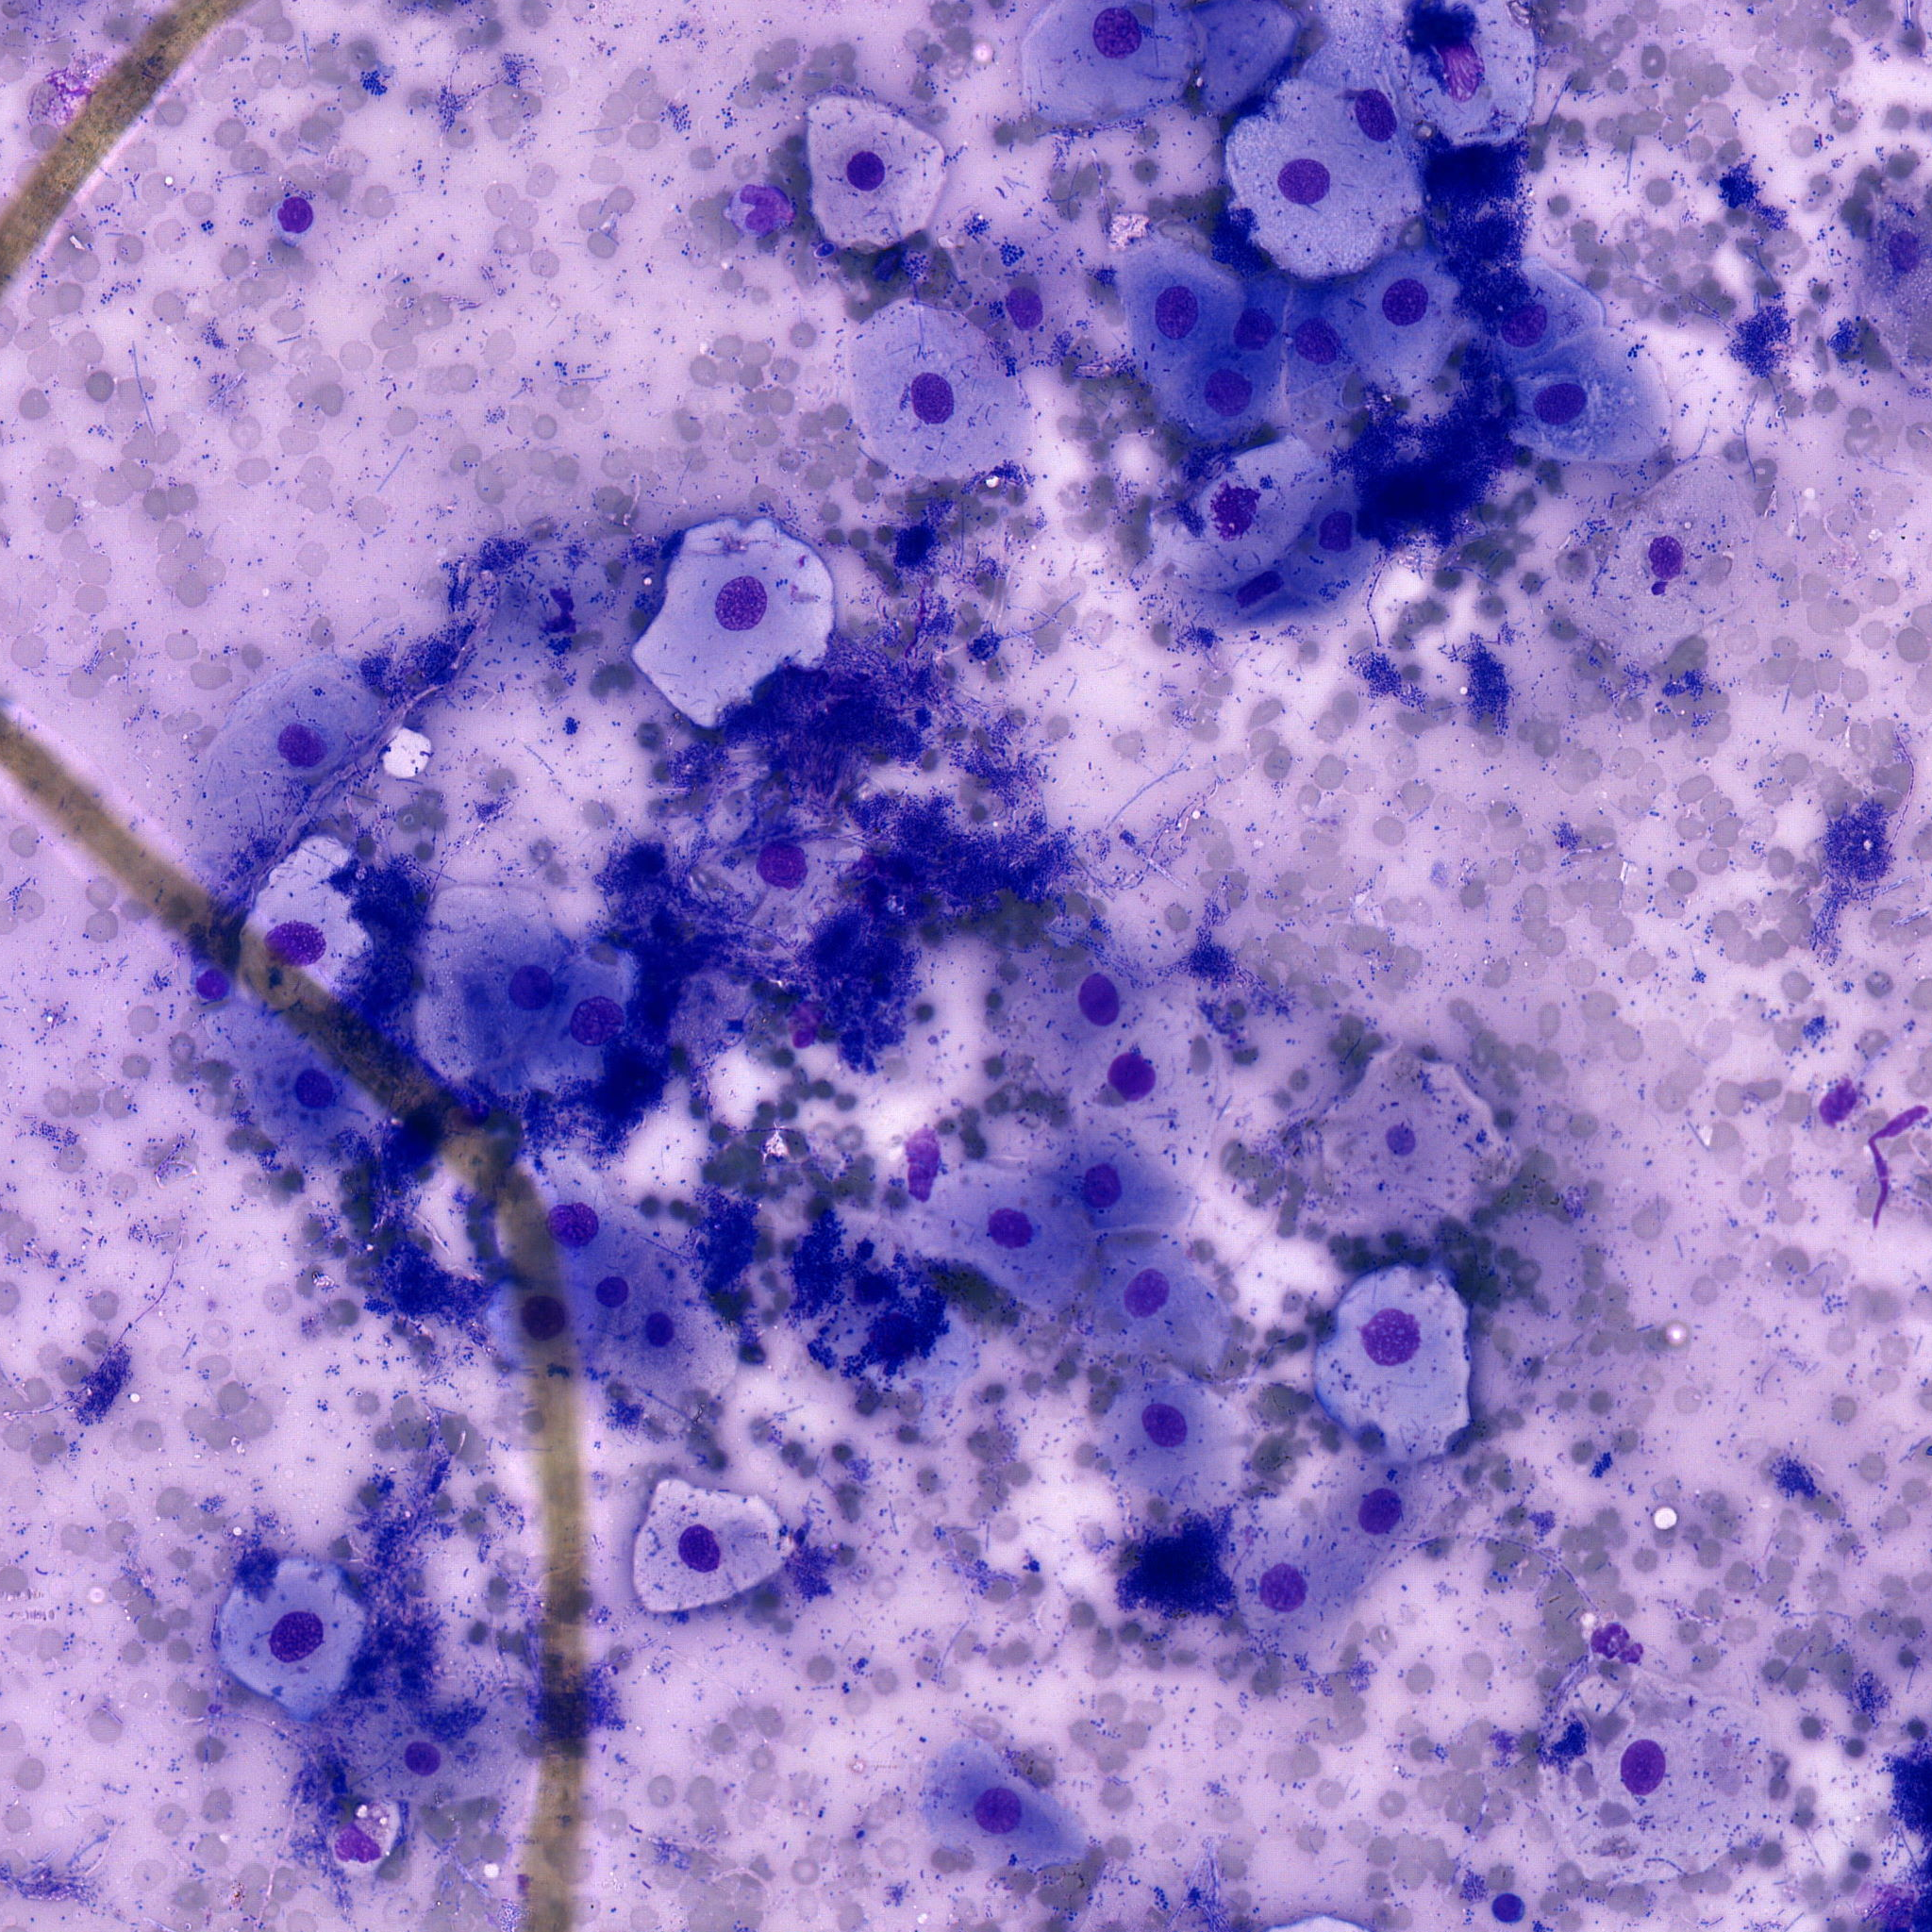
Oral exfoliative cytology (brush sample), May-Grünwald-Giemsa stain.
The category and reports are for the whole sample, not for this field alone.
Sample category I (scale I to IV): normal or benign squamous epithelial cells, no cytological atypia.
Patient's initial cytology report: Normal.
Review of this slide: NILM (glandular cells).
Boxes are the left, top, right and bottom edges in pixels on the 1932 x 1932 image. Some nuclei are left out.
Nuclei: left=1092, top=7, right=1141, bottom=58; left=1354, top=89, right=1396, bottom=142; left=845, top=151, right=884, bottom=191; left=1276, top=158, right=1329, bottom=204; left=1381, top=277, right=1427, bottom=325; left=1005, top=286, right=1042, bottom=329; left=1155, top=286, right=1197, bottom=339; left=1499, top=301, right=1547, bottom=347; left=1233, top=307, right=1275, bottom=349; left=1292, top=318, right=1341, bottom=364; left=1204, top=368, right=1252, bottom=416; left=909, top=373, right=953, bottom=424; left=1533, top=383, right=1586, bottom=425; left=1318, top=510, right=1352, bottom=551; left=1648, top=535, right=1682, bottom=580; left=714, top=577, right=767, bottom=631; left=277, top=722, right=326, bottom=767; left=755, top=839, right=807, bottom=889; left=265, top=920, right=324, bottom=965; left=507, top=964, right=552, bottom=1009; left=1076, top=973, right=1118, bottom=1024; left=568, top=995, right=623, bottom=1043; left=787, top=1001, right=822, bottom=1048; left=1106, top=1048, right=1154, bottom=1102; left=293, top=1066, right=336, bottom=1107; left=1386, top=1124, right=1414, bottom=1156; left=1078, top=1162, right=1121, bottom=1209; left=546, top=1204, right=597, bottom=1246; left=986, top=1207, right=1033, bottom=1247; left=1122, top=1268, right=1168, bottom=1313; left=598, top=1278, right=627, bottom=1305; left=519, top=1294, right=564, bottom=1337; left=641, top=1310, right=673, bottom=1346; left=1360, top=1308, right=1419, bottom=1364; left=1141, top=1400, right=1186, bottom=1447; left=1357, top=1487, right=1401, bottom=1534; left=676, top=1526, right=723, bottom=1571; left=1257, top=1564, right=1306, bottom=1612; left=267, top=1609, right=325, bottom=1663; left=403, top=1741, right=440, bottom=1775; left=1620, top=1740, right=1665, bottom=1795; left=972, top=1786, right=1020, bottom=1832